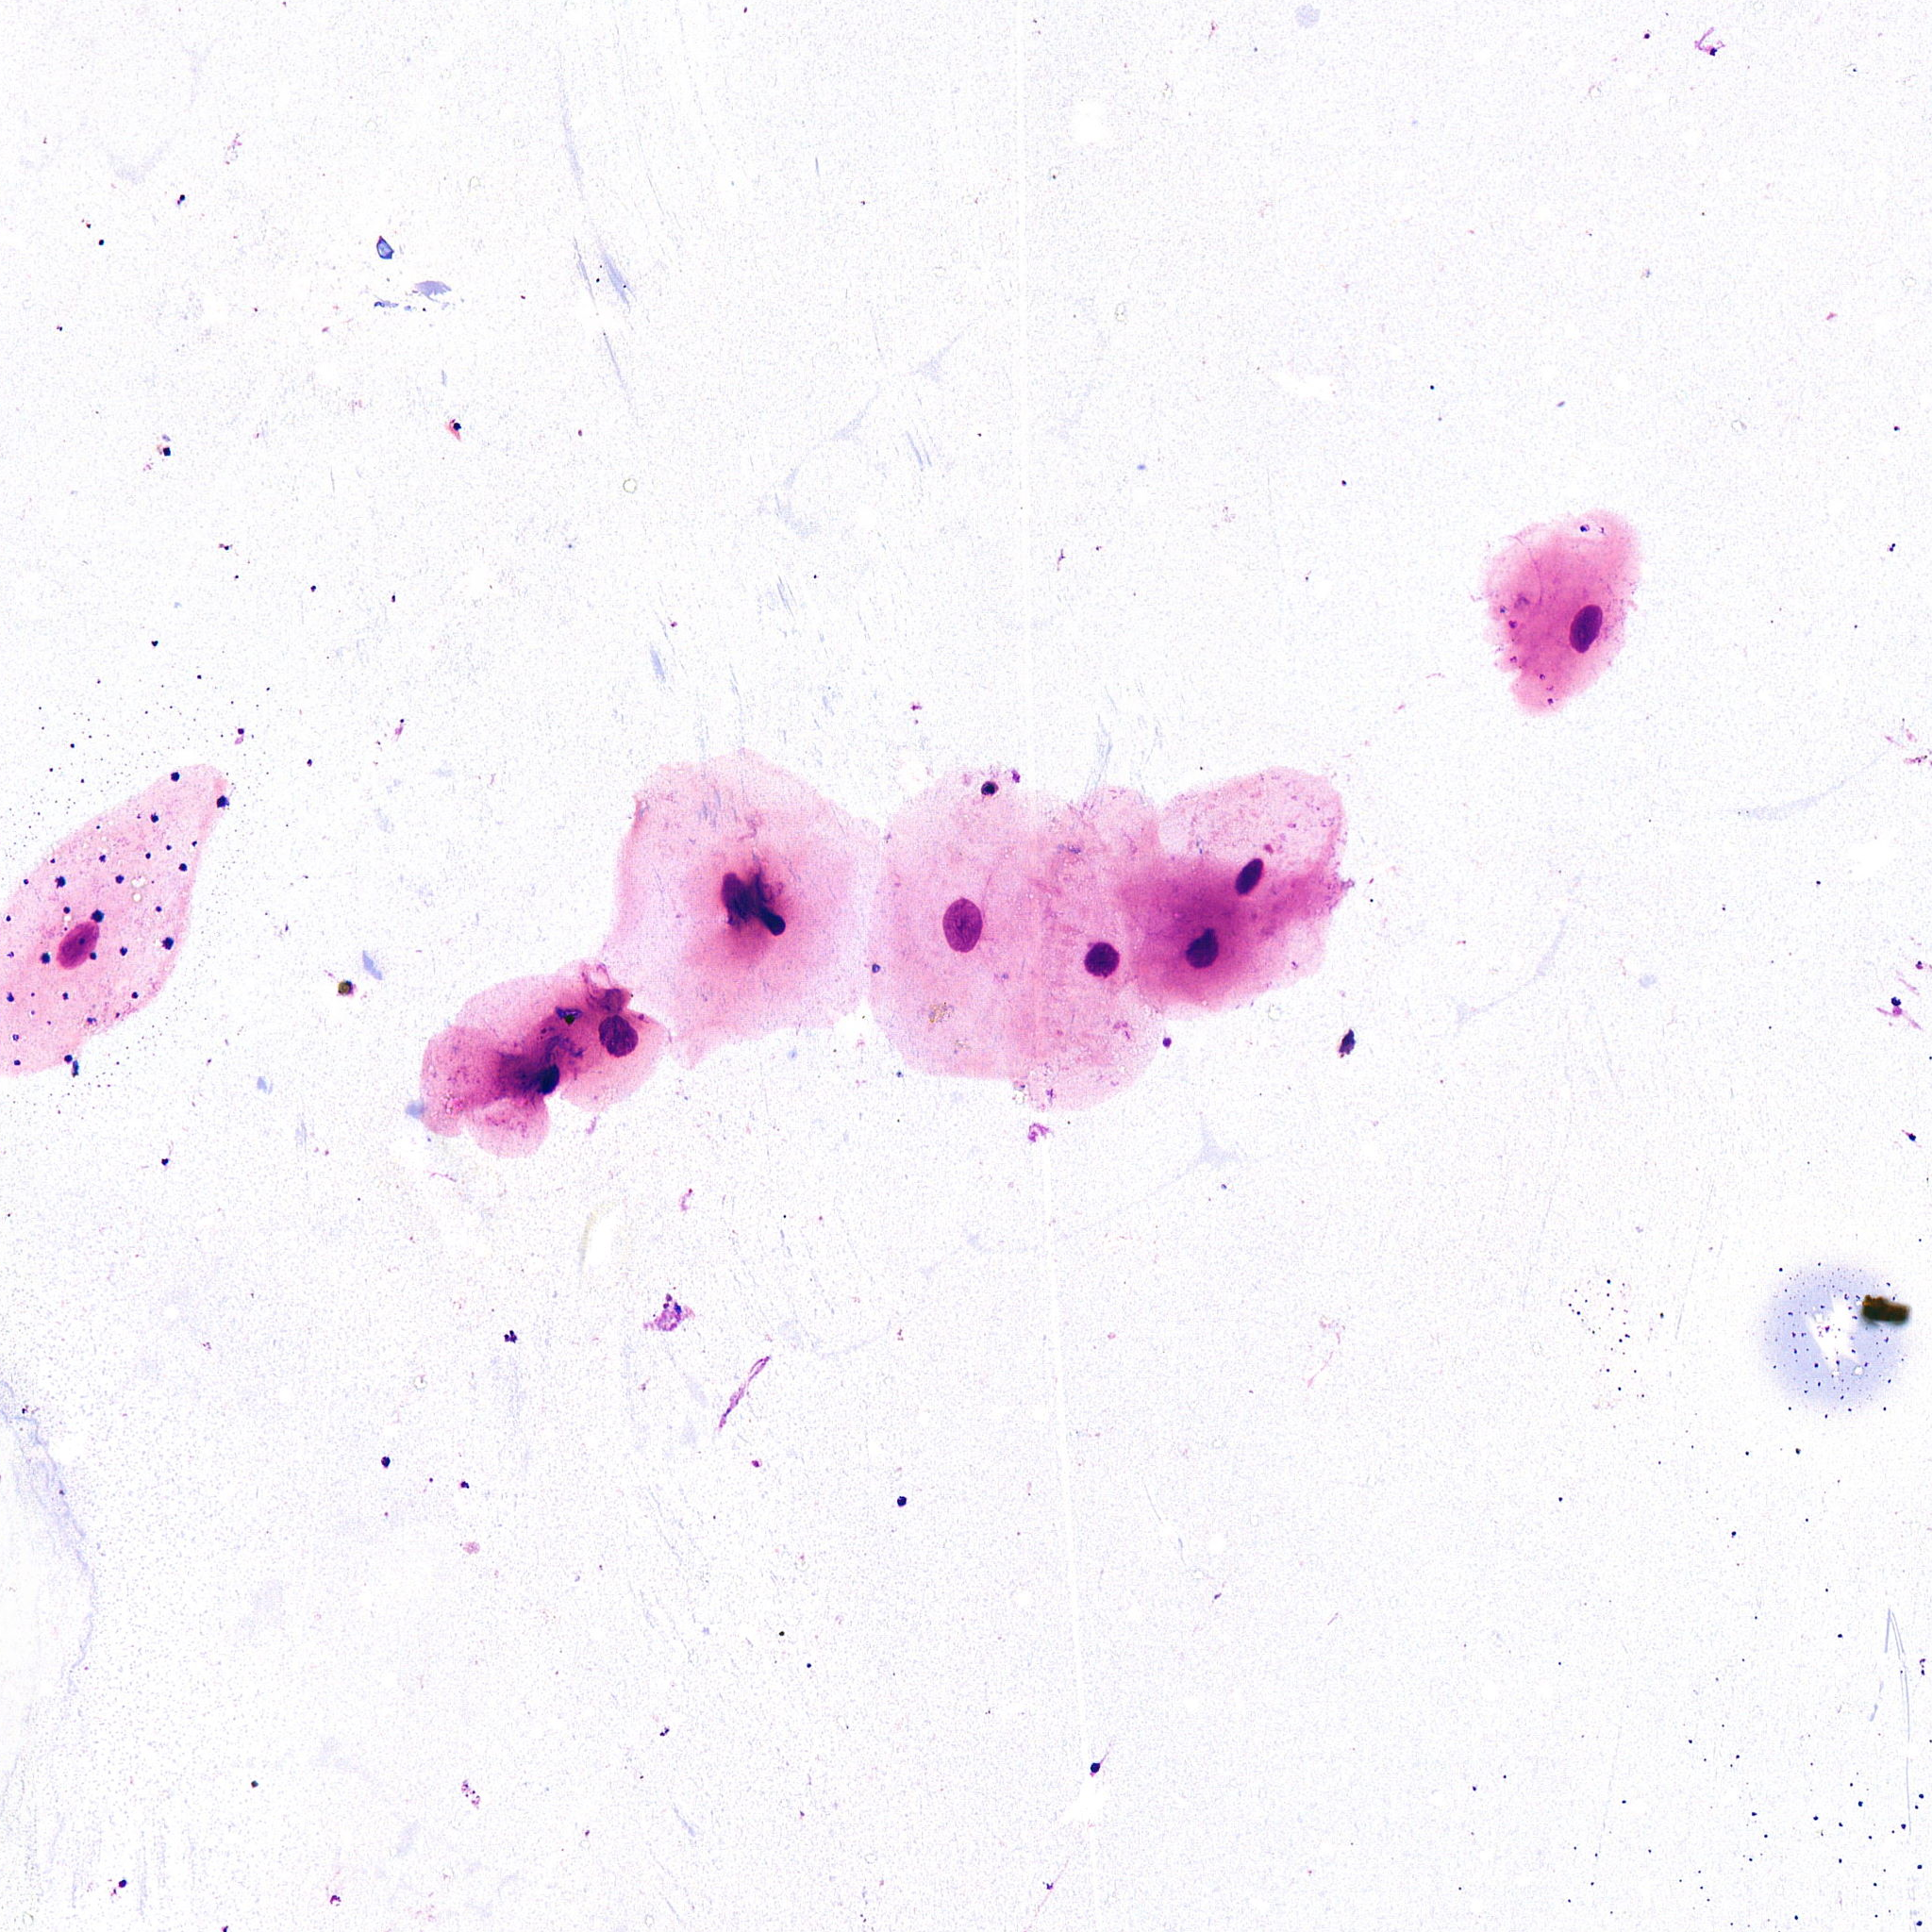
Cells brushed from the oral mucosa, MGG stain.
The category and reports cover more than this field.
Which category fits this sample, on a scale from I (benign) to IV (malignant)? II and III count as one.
Category I: benign squamous cells without atypia.
Original report on the patient: Normal.
Later read of this slide: Normal.
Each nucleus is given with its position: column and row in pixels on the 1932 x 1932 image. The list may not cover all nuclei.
Nuclei: column 1587, row 629; column 1250, row 877; column 737, row 895; column 963, row 925; column 78, row 945; column 1202, row 952; column 1103, row 959; column 617, row 1036